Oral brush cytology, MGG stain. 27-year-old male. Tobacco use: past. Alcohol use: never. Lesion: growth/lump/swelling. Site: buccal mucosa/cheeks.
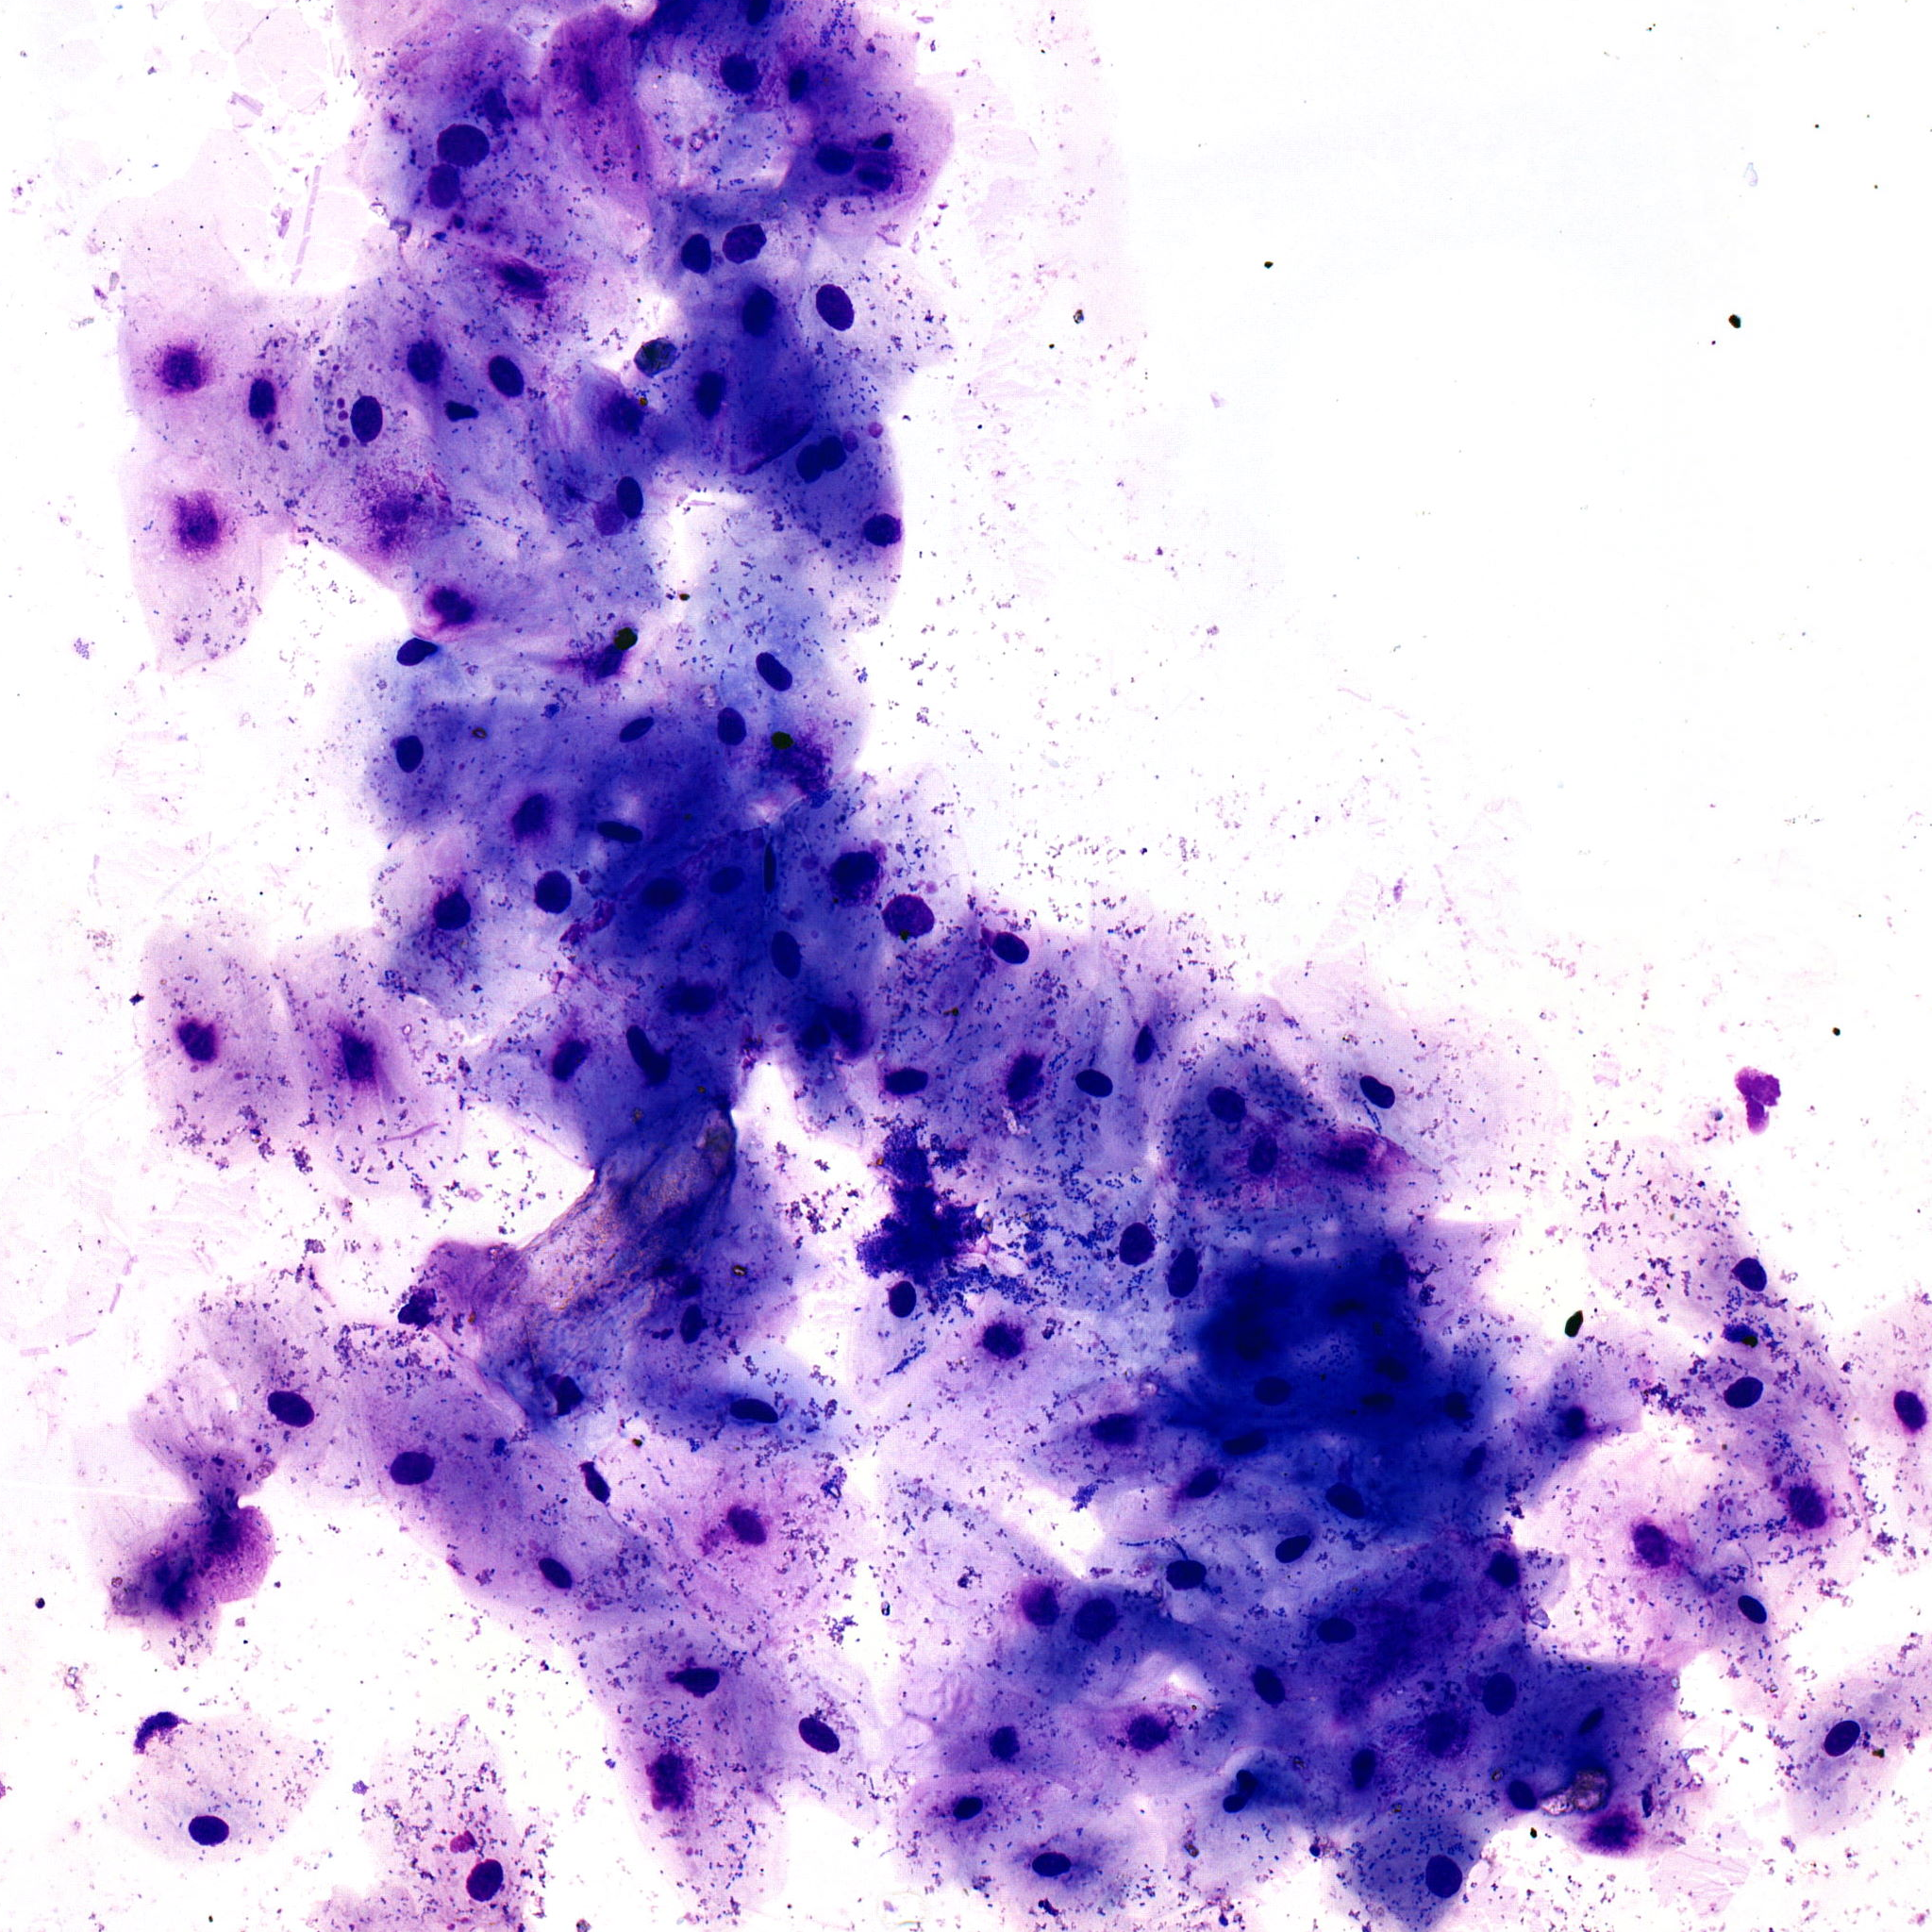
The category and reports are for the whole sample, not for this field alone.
The sample was graded category I on a scale from I to IV: normal or benign squamous epithelial cells, no cytological atypia.
Original report on the patient: Normal.
Later read of this slide: Normal.
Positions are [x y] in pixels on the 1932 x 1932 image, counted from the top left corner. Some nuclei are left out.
Nuclei: [740 74]; [463 146]; [835 158]; [444 186]; [744 243]; [696 253]; [835 307]; [759 311]; [425 362]; [506 376]; [709 394]; [262 399]; [366 420]; [808 465]; [629 497]; [882 530]; [451 607]; [774 672]; [732 726]; [637 729]; [408 753]; [855 873]; [553 892]; [664 894]; [451 909]; [908 916]; [1009 947]; [785 954]; [698 997]; [198 1041]; [1145 1044]; [358 1058]; [570 1060]; [1025 1078]; [905 1082]; [1094 1083]; [1377 1092]; [1226 1106]; [1262 1154]; [1136 1244]; [1396 1268]; [1182 1274]; [1749 1274]; [903 1299]; [1003 1341]; [1274 1391]; [1743 1392]; [291 1408]; [753 1410]; [1911 1410]; [1113 1429]; [412 1468]; [1345 1502]; [1808 1507]; [746 1524]; [226 1533]; [1652 1545]; [1293 1549]; [1502 1569]; [556 1573]; [1186 1575]; [1039 1603]; [1752 1608]; [1096 1619]; [1336 1629]; [695 1682]; [1268 1685]; [1499 1694]; [1149 1732]; [819 1733]; [1842 1738]; [1004 1743]; [1363 1767]; [968 1808]; [208 1830]; [1051 1864]; [1444 1876]; [484 1880]